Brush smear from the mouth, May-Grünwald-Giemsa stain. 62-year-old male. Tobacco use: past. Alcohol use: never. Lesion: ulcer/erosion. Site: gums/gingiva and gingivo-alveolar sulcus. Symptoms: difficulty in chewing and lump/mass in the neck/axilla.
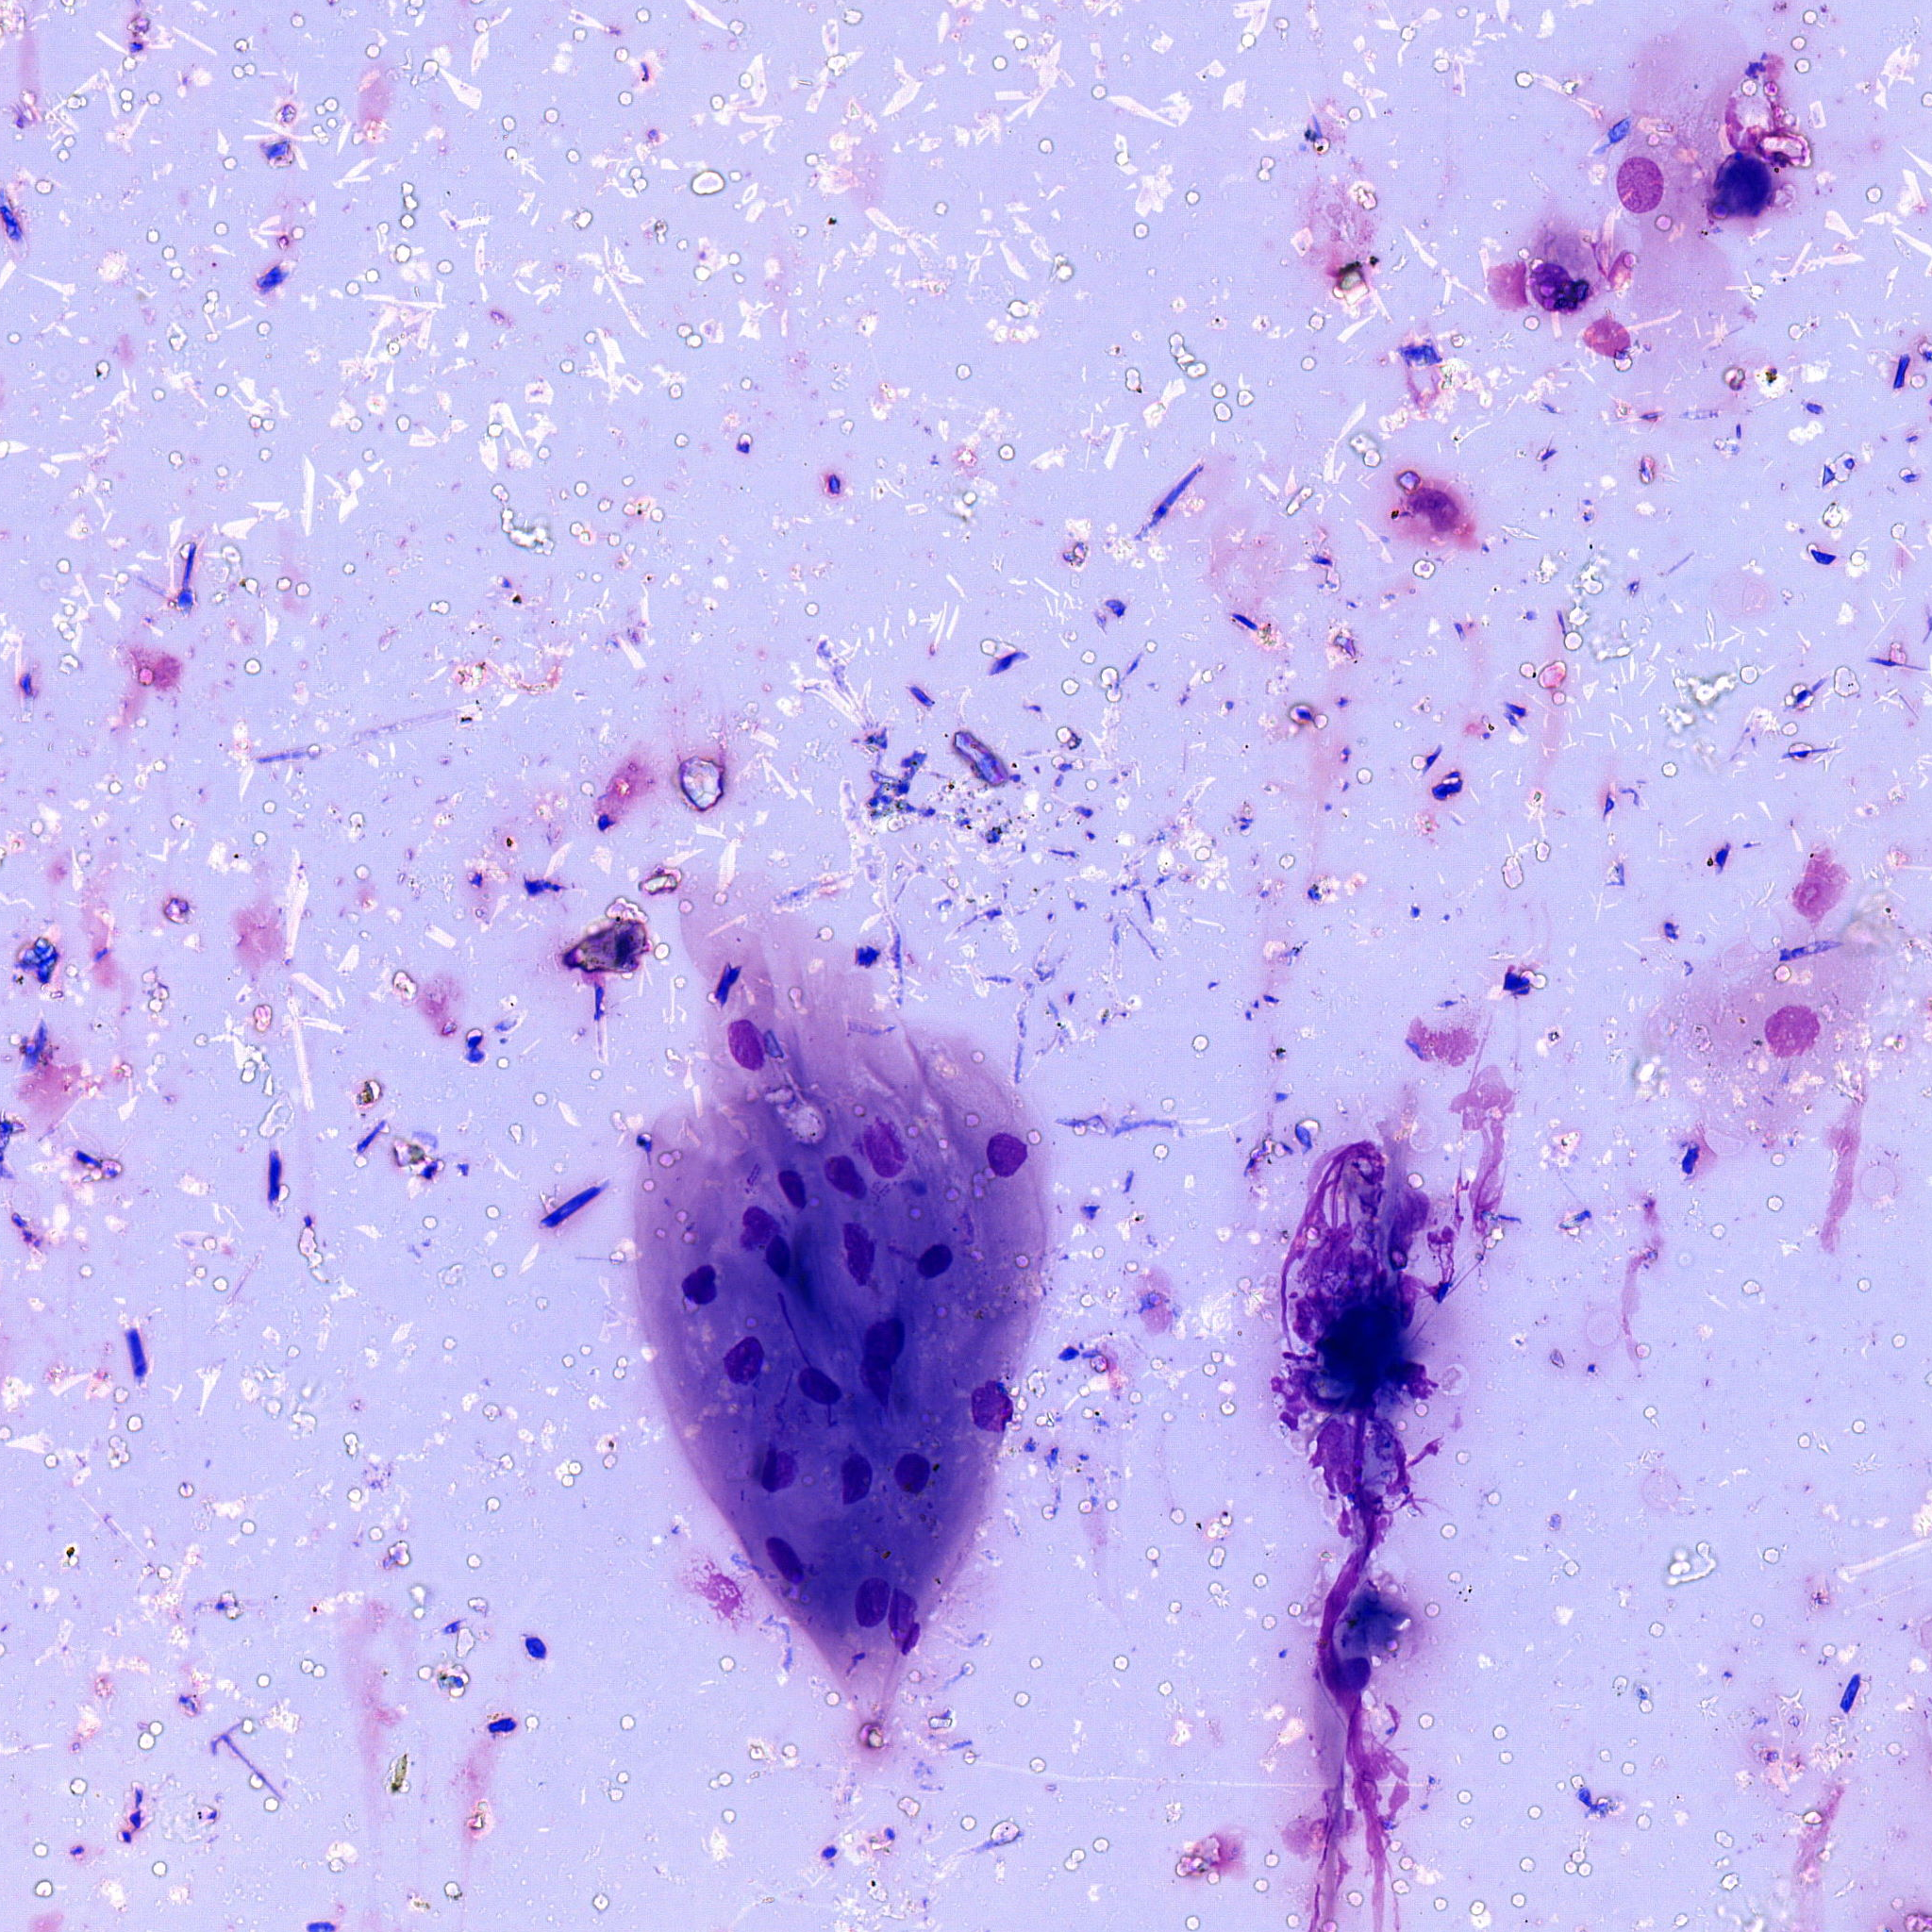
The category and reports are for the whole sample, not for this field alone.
Sample category IV (scale I to IV): malignant cells.
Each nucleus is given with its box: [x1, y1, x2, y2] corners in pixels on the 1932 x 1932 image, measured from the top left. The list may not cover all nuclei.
Nuclei: [1616, 157, 1663, 212]; [1718, 155, 1774, 216]; [1585, 320, 1629, 355]; [1766, 1007, 1820, 1056]; [728, 1023, 763, 1070]; [989, 1135, 1025, 1175]; [824, 1155, 866, 1198]; [778, 1170, 806, 1207]; [842, 1223, 874, 1285]; [765, 1235, 789, 1274]; [916, 1243, 952, 1278]; [681, 1265, 716, 1304]; [723, 1336, 763, 1384]; [859, 1317, 904, 1406]; [798, 1367, 841, 1407]; [760, 1447, 798, 1491]; [893, 1453, 929, 1494]; [841, 1452, 872, 1504]; [765, 1538, 803, 1584]; [857, 1578, 890, 1627]
First report, for the patient: Squamous cell carcinoma.
Second report, for this slide: SCC.